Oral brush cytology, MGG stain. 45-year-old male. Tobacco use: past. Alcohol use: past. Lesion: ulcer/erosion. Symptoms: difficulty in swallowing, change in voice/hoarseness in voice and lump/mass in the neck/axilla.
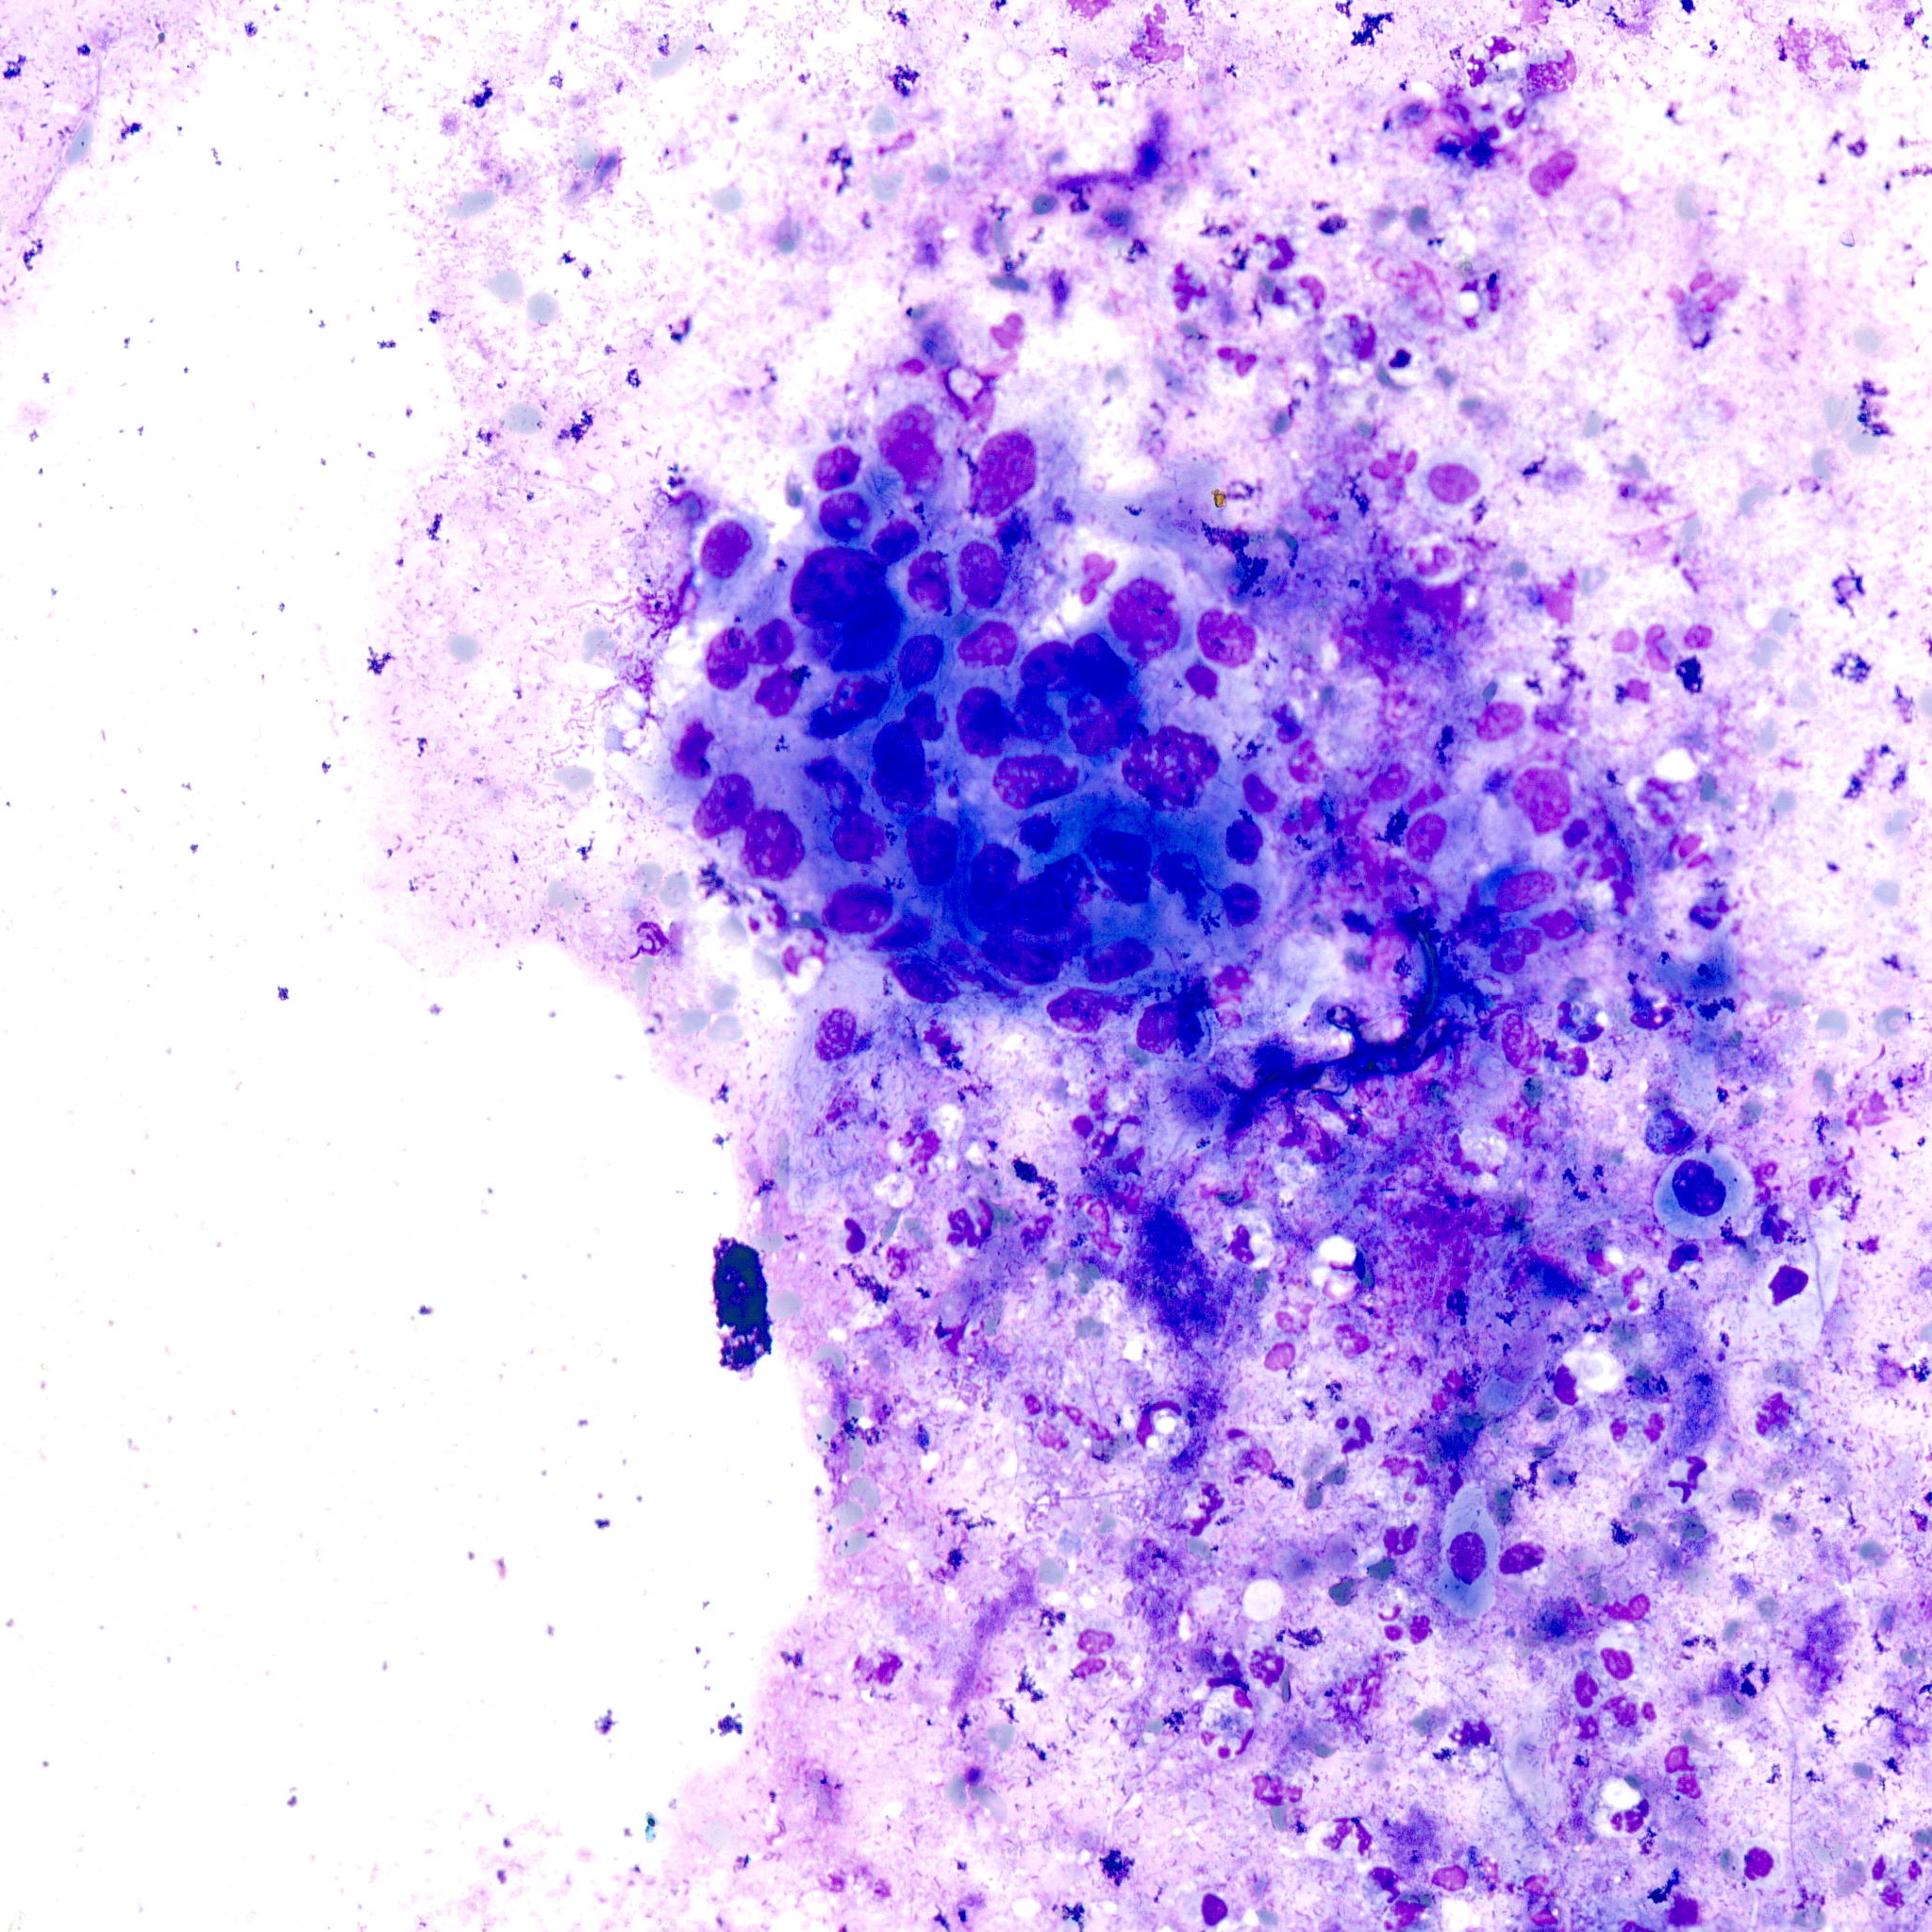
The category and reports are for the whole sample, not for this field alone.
Sample category II or III (scale I to IV): changes from mild to suspicious, short of a definite malignant diagnosis.
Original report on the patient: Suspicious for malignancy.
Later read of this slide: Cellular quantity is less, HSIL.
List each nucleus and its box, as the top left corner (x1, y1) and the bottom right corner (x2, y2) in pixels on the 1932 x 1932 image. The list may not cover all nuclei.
Nuclei: x1=1529, y1=151, x2=1575, y2=195; x1=812, y1=446, x2=860, y2=490; x1=973, y1=432, x2=1034, y2=516; x1=822, y1=492, x2=868, y2=541; x1=701, y1=523, x2=753, y2=576; x1=960, y1=542, x2=1005, y2=608; x1=908, y1=552, x2=950, y2=611; x1=792, y1=549, x2=874, y2=625; x1=1109, y1=579, x2=1180, y2=663; x1=1197, y1=610, x2=1257, y2=665; x1=959, y1=621, x2=1015, y2=663; x1=750, y1=619, x2=793, y2=667; x1=705, y1=626, x2=749, y2=690; x1=757, y1=668, x2=804, y2=719; x1=1478, y1=703, x2=1525, y2=741; x1=956, y1=687, x2=1003, y2=758; x1=1070, y1=694, x2=1144, y2=756; x1=672, y1=722, x2=711, y2=779; x1=1123, y1=730, x2=1218, y2=803; x1=992, y1=753, x2=1080, y2=809; x1=1369, y1=762, x2=1409, y2=803; x1=1515, y1=769, x2=1568, y2=835; x1=693, y1=773, x2=752, y2=838; x1=832, y1=810, x2=879, y2=860; x1=1407, y1=813, x2=1445, y2=863; x1=1224, y1=814, x2=1263, y2=865; x1=741, y1=810, x2=804, y2=881; x1=907, y1=817, x2=958, y2=885; x1=1500, y1=872, x2=1556, y2=909; x1=1220, y1=882, x2=1261, y2=925; x1=824, y1=885, x2=892, y2=933; x1=868, y1=920, x2=935, y2=953; x1=1110, y1=938, x2=1153, y2=972; x1=891, y1=963, x2=960, y2=1002; x1=1048, y1=988, x2=1106, y2=1031; x1=1135, y1=1003, x2=1178, y2=1053; x1=815, y1=1009, x2=855, y2=1058; x1=1501, y1=1014, x2=1541, y2=1073; x1=1671, y1=1159, x2=1726, y2=1217; x1=1447, y1=1530, x2=1487, y2=1584; x1=1498, y1=1542, x2=1546, y2=1574